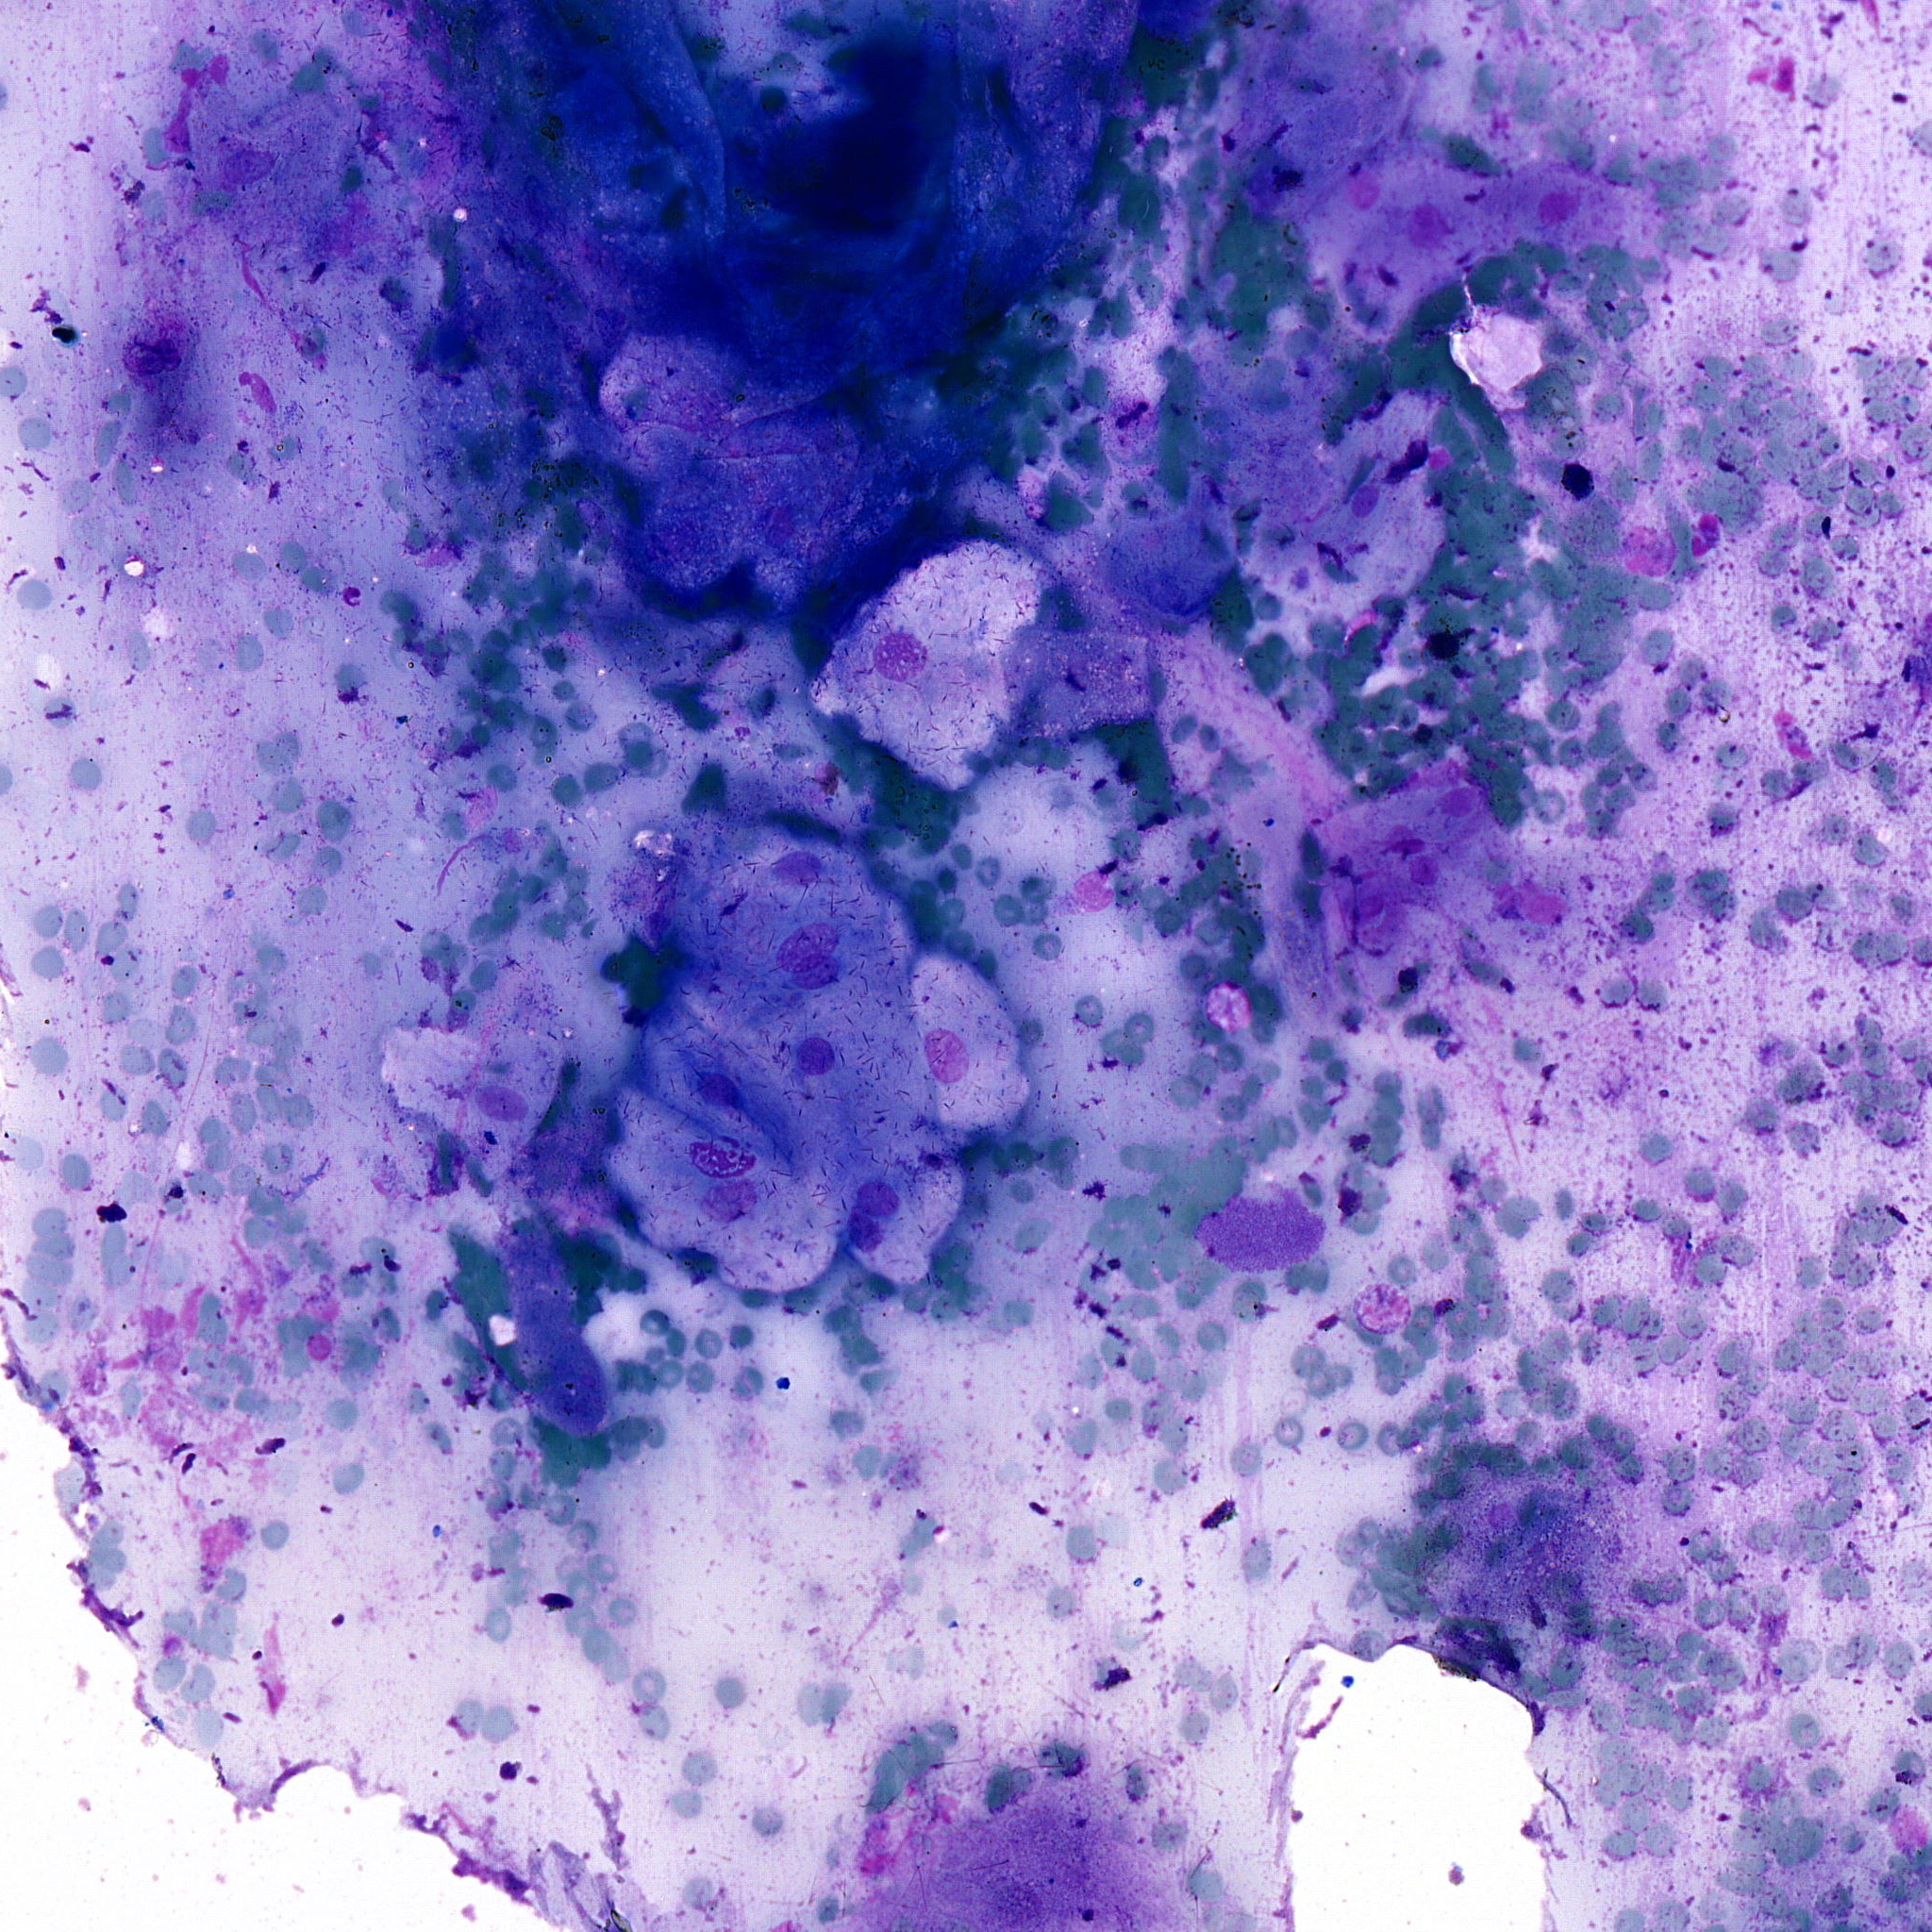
Brush smear from the mouth, MGG stain.
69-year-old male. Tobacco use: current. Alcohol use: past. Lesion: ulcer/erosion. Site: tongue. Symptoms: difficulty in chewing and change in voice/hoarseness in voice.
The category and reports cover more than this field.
Sample category I (scale I to IV): benign squamous cells without atypia.
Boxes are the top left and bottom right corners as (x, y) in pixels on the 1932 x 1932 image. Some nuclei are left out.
Nuclei: (226, 152), (273, 184); (1348, 170), (1380, 209); (1540, 193), (1578, 226); (1408, 203), (1453, 247); (875, 638), (925, 679); (1437, 786), (1477, 817); (773, 851), (822, 885); (1411, 857), (1439, 884); (1073, 873), (1114, 911); (776, 923), (838, 970); (791, 956), (838, 991); (924, 1030), (969, 1081); (796, 1037), (834, 1075); (699, 1072), (739, 1106); (855, 1182), (898, 1216); (704, 1179), (754, 1223); (847, 1211), (882, 1252)
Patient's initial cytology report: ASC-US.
Review of this slide: NILM.